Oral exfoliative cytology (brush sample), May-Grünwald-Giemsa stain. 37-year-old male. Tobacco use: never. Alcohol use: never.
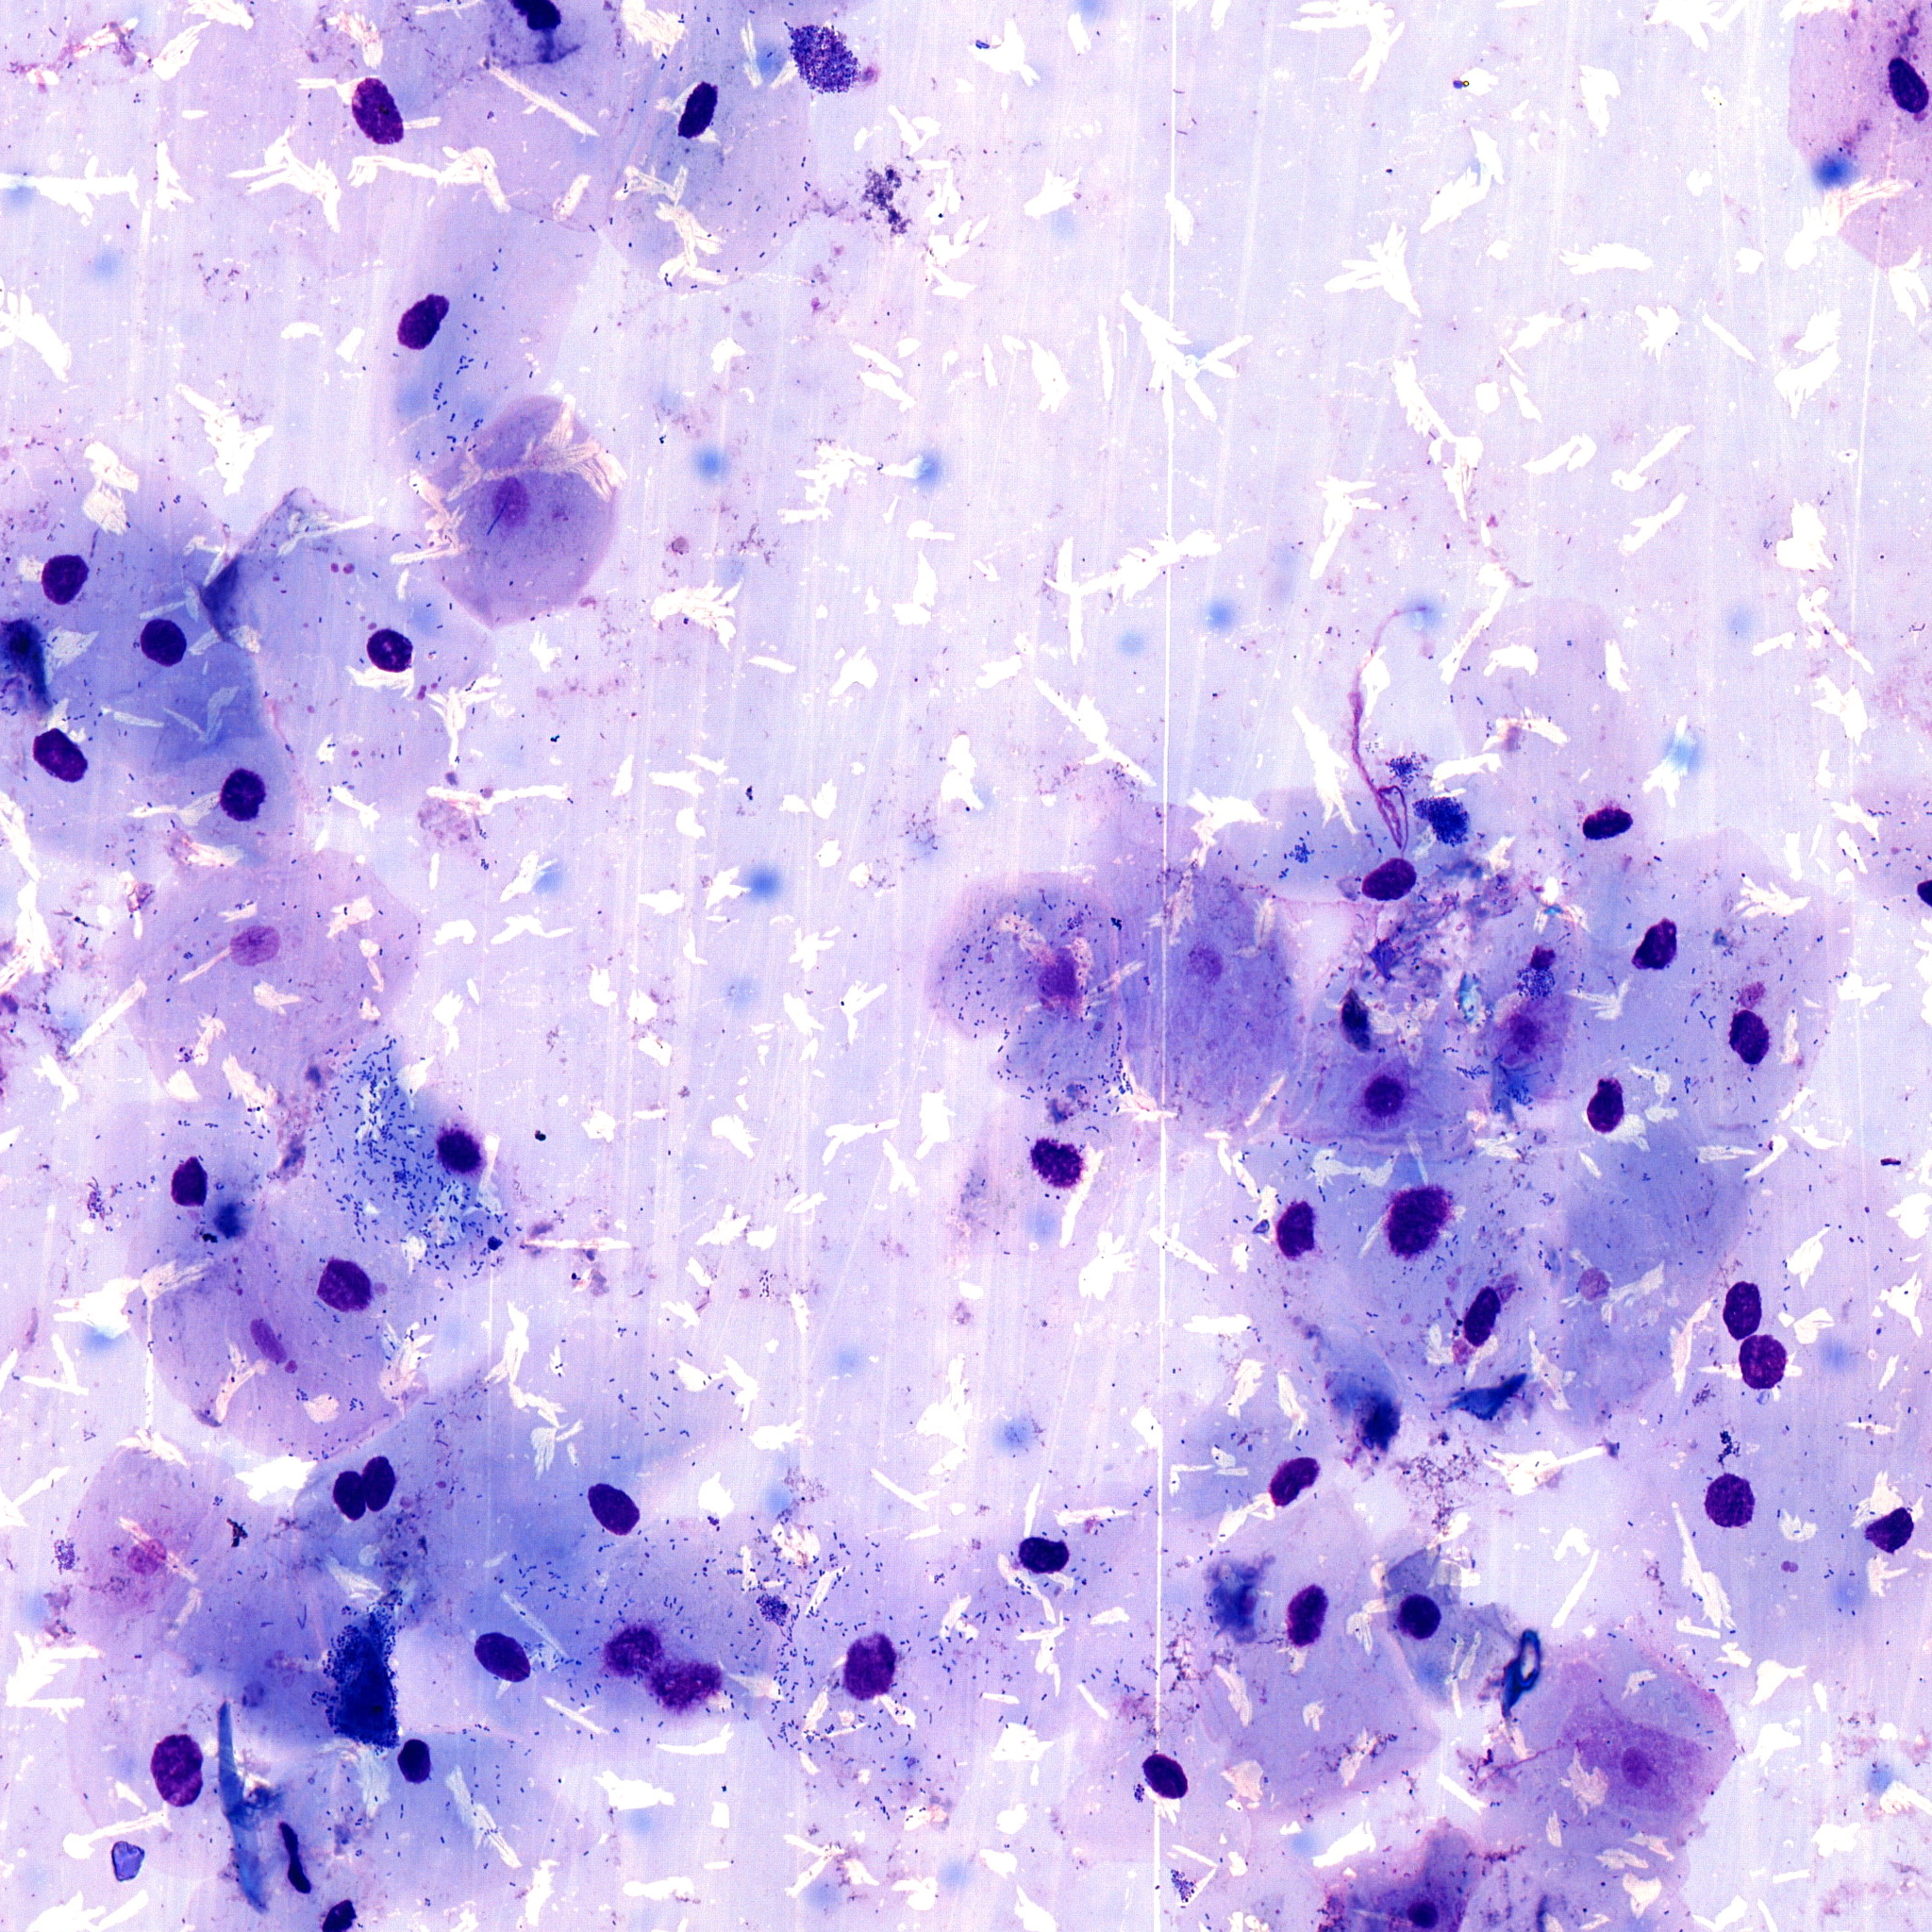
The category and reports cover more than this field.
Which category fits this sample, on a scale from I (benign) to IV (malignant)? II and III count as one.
Category I: benign squamous cells without atypia.
Original report on the patient: Superficial squamous epithelial cells in an amorphous background.
Later read of this slide: NILM.
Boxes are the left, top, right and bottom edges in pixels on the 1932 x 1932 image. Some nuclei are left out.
Nuclei: left=1887, top=56, right=1931, bottom=116; left=352, top=75, right=404, bottom=143; left=676, top=82, right=718, bottom=138; left=396, top=291, right=450, bottom=348; left=491, top=476, right=528, bottom=528; left=40, top=554, right=89, bottom=604; left=137, top=617, right=188, bottom=667; left=365, top=627, right=411, bottom=672; left=32, top=728, right=88, bottom=782; left=218, top=768, right=267, bottom=822; left=1580, top=804, right=1631, bottom=839; left=1361, top=857, right=1416, bottom=901; left=1632, top=919, right=1677, bottom=970; left=1341, top=990, right=1370, bottom=1054; left=1728, top=1008, right=1770, bottom=1067; left=1360, top=1073, right=1407, bottom=1124; left=1586, top=1079, right=1623, bottom=1132; left=435, top=1124, right=484, bottom=1174; left=170, top=1156, right=208, bottom=1207; left=1274, top=1200, right=1316, bottom=1258; left=316, top=1258, right=373, bottom=1312; left=1463, top=1285, right=1502, bottom=1347; left=1268, top=1457, right=1317, bottom=1505; left=362, top=1456, right=396, bottom=1510; left=332, top=1470, right=367, bottom=1520; left=587, top=1483, right=641, bottom=1535; left=1016, top=1535, right=1067, bottom=1574; left=1284, top=1585, right=1326, bottom=1645; left=1395, top=1592, right=1441, bottom=1640; left=473, top=1632, right=531, bottom=1683; left=840, top=1633, right=896, bottom=1699; left=397, top=1738, right=431, bottom=1783; left=149, top=1732, right=203, bottom=1805; left=1142, top=1753, right=1187, bottom=1798; left=1407, top=1899, right=1439, bottom=1931